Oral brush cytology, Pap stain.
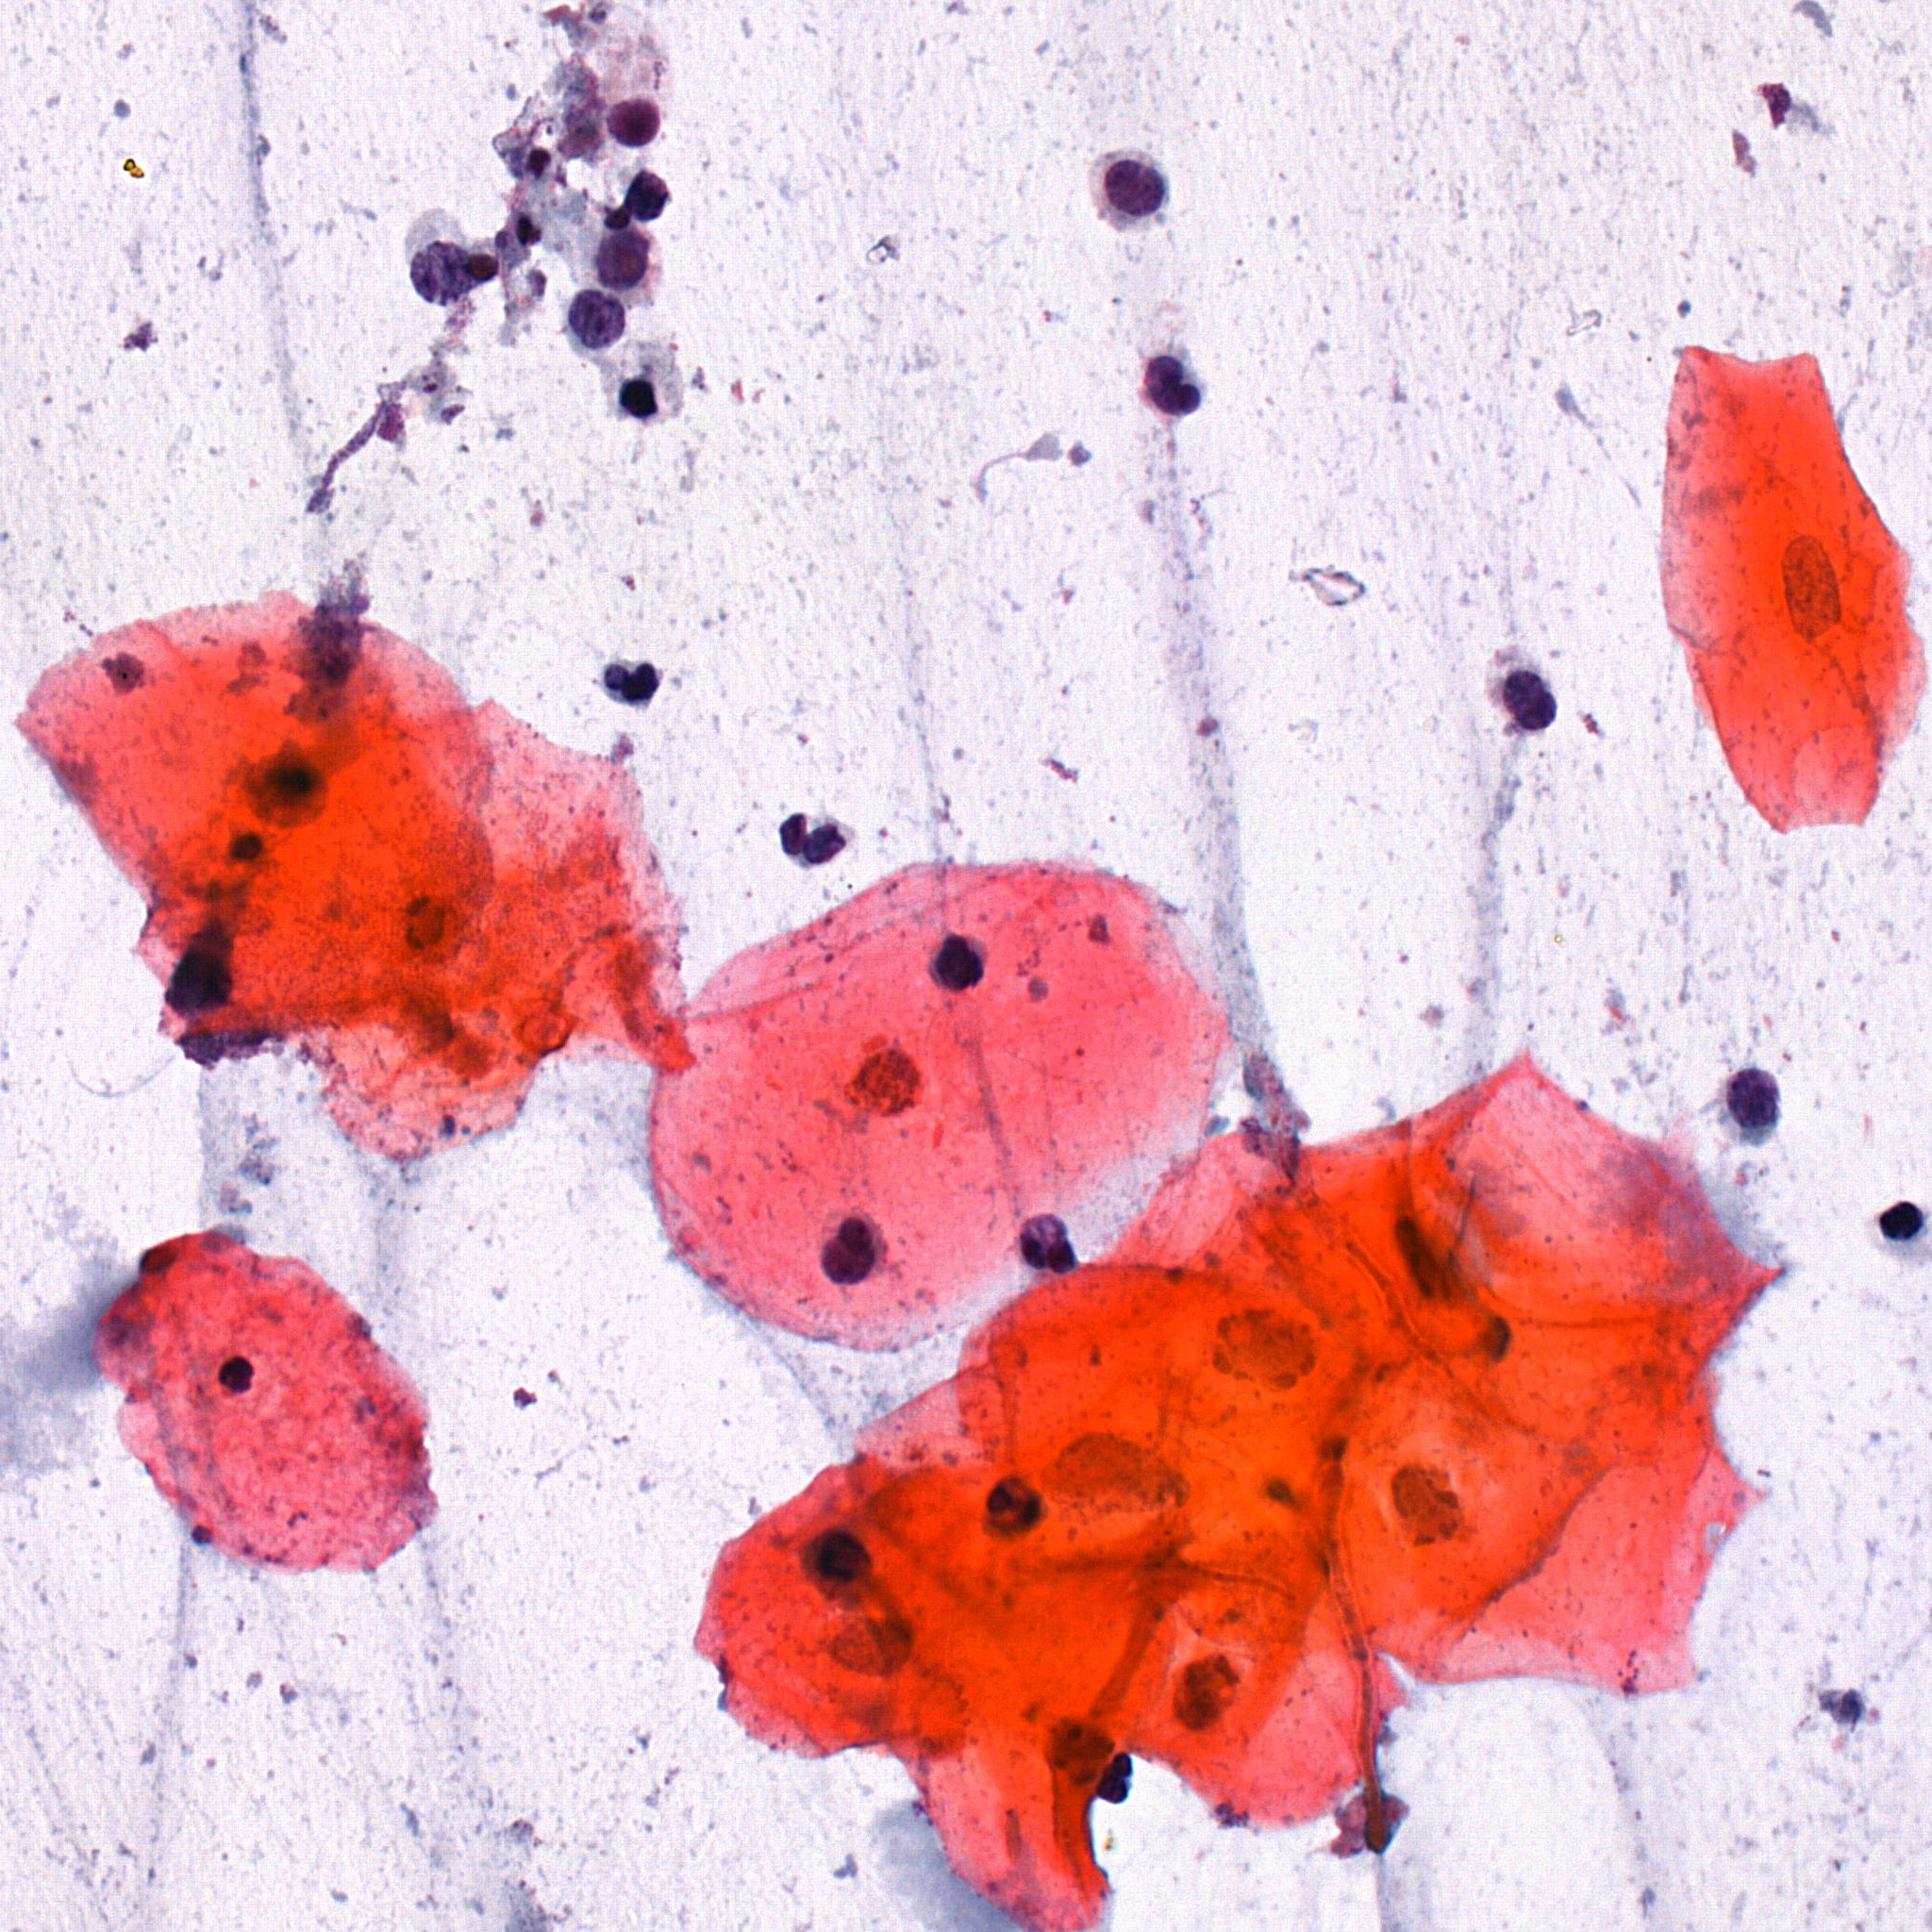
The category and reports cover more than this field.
Sample category I (scale I to IV): normal or benign squamous epithelial cells, no cytological atypia.
Patient's initial cytology report: Normal.
Review of this slide: Normal, not good stain.
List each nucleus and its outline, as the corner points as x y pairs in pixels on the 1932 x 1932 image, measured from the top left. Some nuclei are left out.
1. Nucleus: [1785 555 1786 606 1792 627 1804 638 1820 638 1824 636 1839 622 1841 614 1840 585 1826 548 1815 536 1804 536 1791 541 1788 545]
2. Nucleus: [102 662 114 688 118 691 128 693 141 689 145 684 147 678 146 670 131 654 119 653 109 655]
3. Nucleus: [242 786 242 793 252 809 259 816 272 822 287 824 304 822 321 809 324 804 324 791 316 779 313 770 296 761 272 760 263 763 248 774]
4. Nucleus: [856 1067 856 1094 863 1106 883 1113 898 1114 905 1111 913 1102 917 1091 917 1080 911 1070 901 1059 887 1053 875 1053 861 1058]
5. Nucleus: [1214 1341 1214 1360 1220 1373 1228 1381 1246 1388 1256 1390 1296 1390 1307 1385 1311 1380 1318 1366 1318 1350 1311 1335 1300 1324 1277 1313 1241 1313 1224 1318 1219 1323]
6. Nucleus: [217 1374 218 1381 226 1392 229 1394 240 1393 246 1391 250 1388 254 1369 246 1357 238 1355 224 1361]
7. Nucleus: [1041 1483 1044 1494 1054 1503 1070 1505 1076 1509 1084 1511 1100 1511 1119 1507 1137 1507 1174 1501 1183 1492 1186 1482 1184 1474 1179 1469 1164 1463 1153 1449 1142 1442 1122 1436 1097 1436 1081 1439 1072 1444 1068 1450 1045 1470]
8. Nucleus: [1393 1489 1393 1497 1399 1512 1407 1529 1414 1537 1420 1539 1424 1543 1435 1545 1449 1541 1456 1534 1461 1519 1461 1508 1451 1492 1437 1477 1420 1469 1407 1470 1398 1475]
9. Nucleus: [804 1546 804 1562 809 1577 825 1589 854 1590 867 1584 873 1577 873 1560 869 1550 858 1540 849 1534 826 1534 808 1541]
10. Nucleus: [833 1638 833 1650 842 1662 870 1670 887 1670 893 1667 906 1656 910 1646 908 1633 899 1626 847 1624 841 1627]
11. Nucleus: [1174 1690 1174 1707 1178 1718 1192 1728 1206 1728 1210 1726 1216 1720 1224 1716 1235 1705 1238 1697 1238 1682 1235 1668 1226 1661 1216 1658 1203 1658 1192 1664 1180 1677]